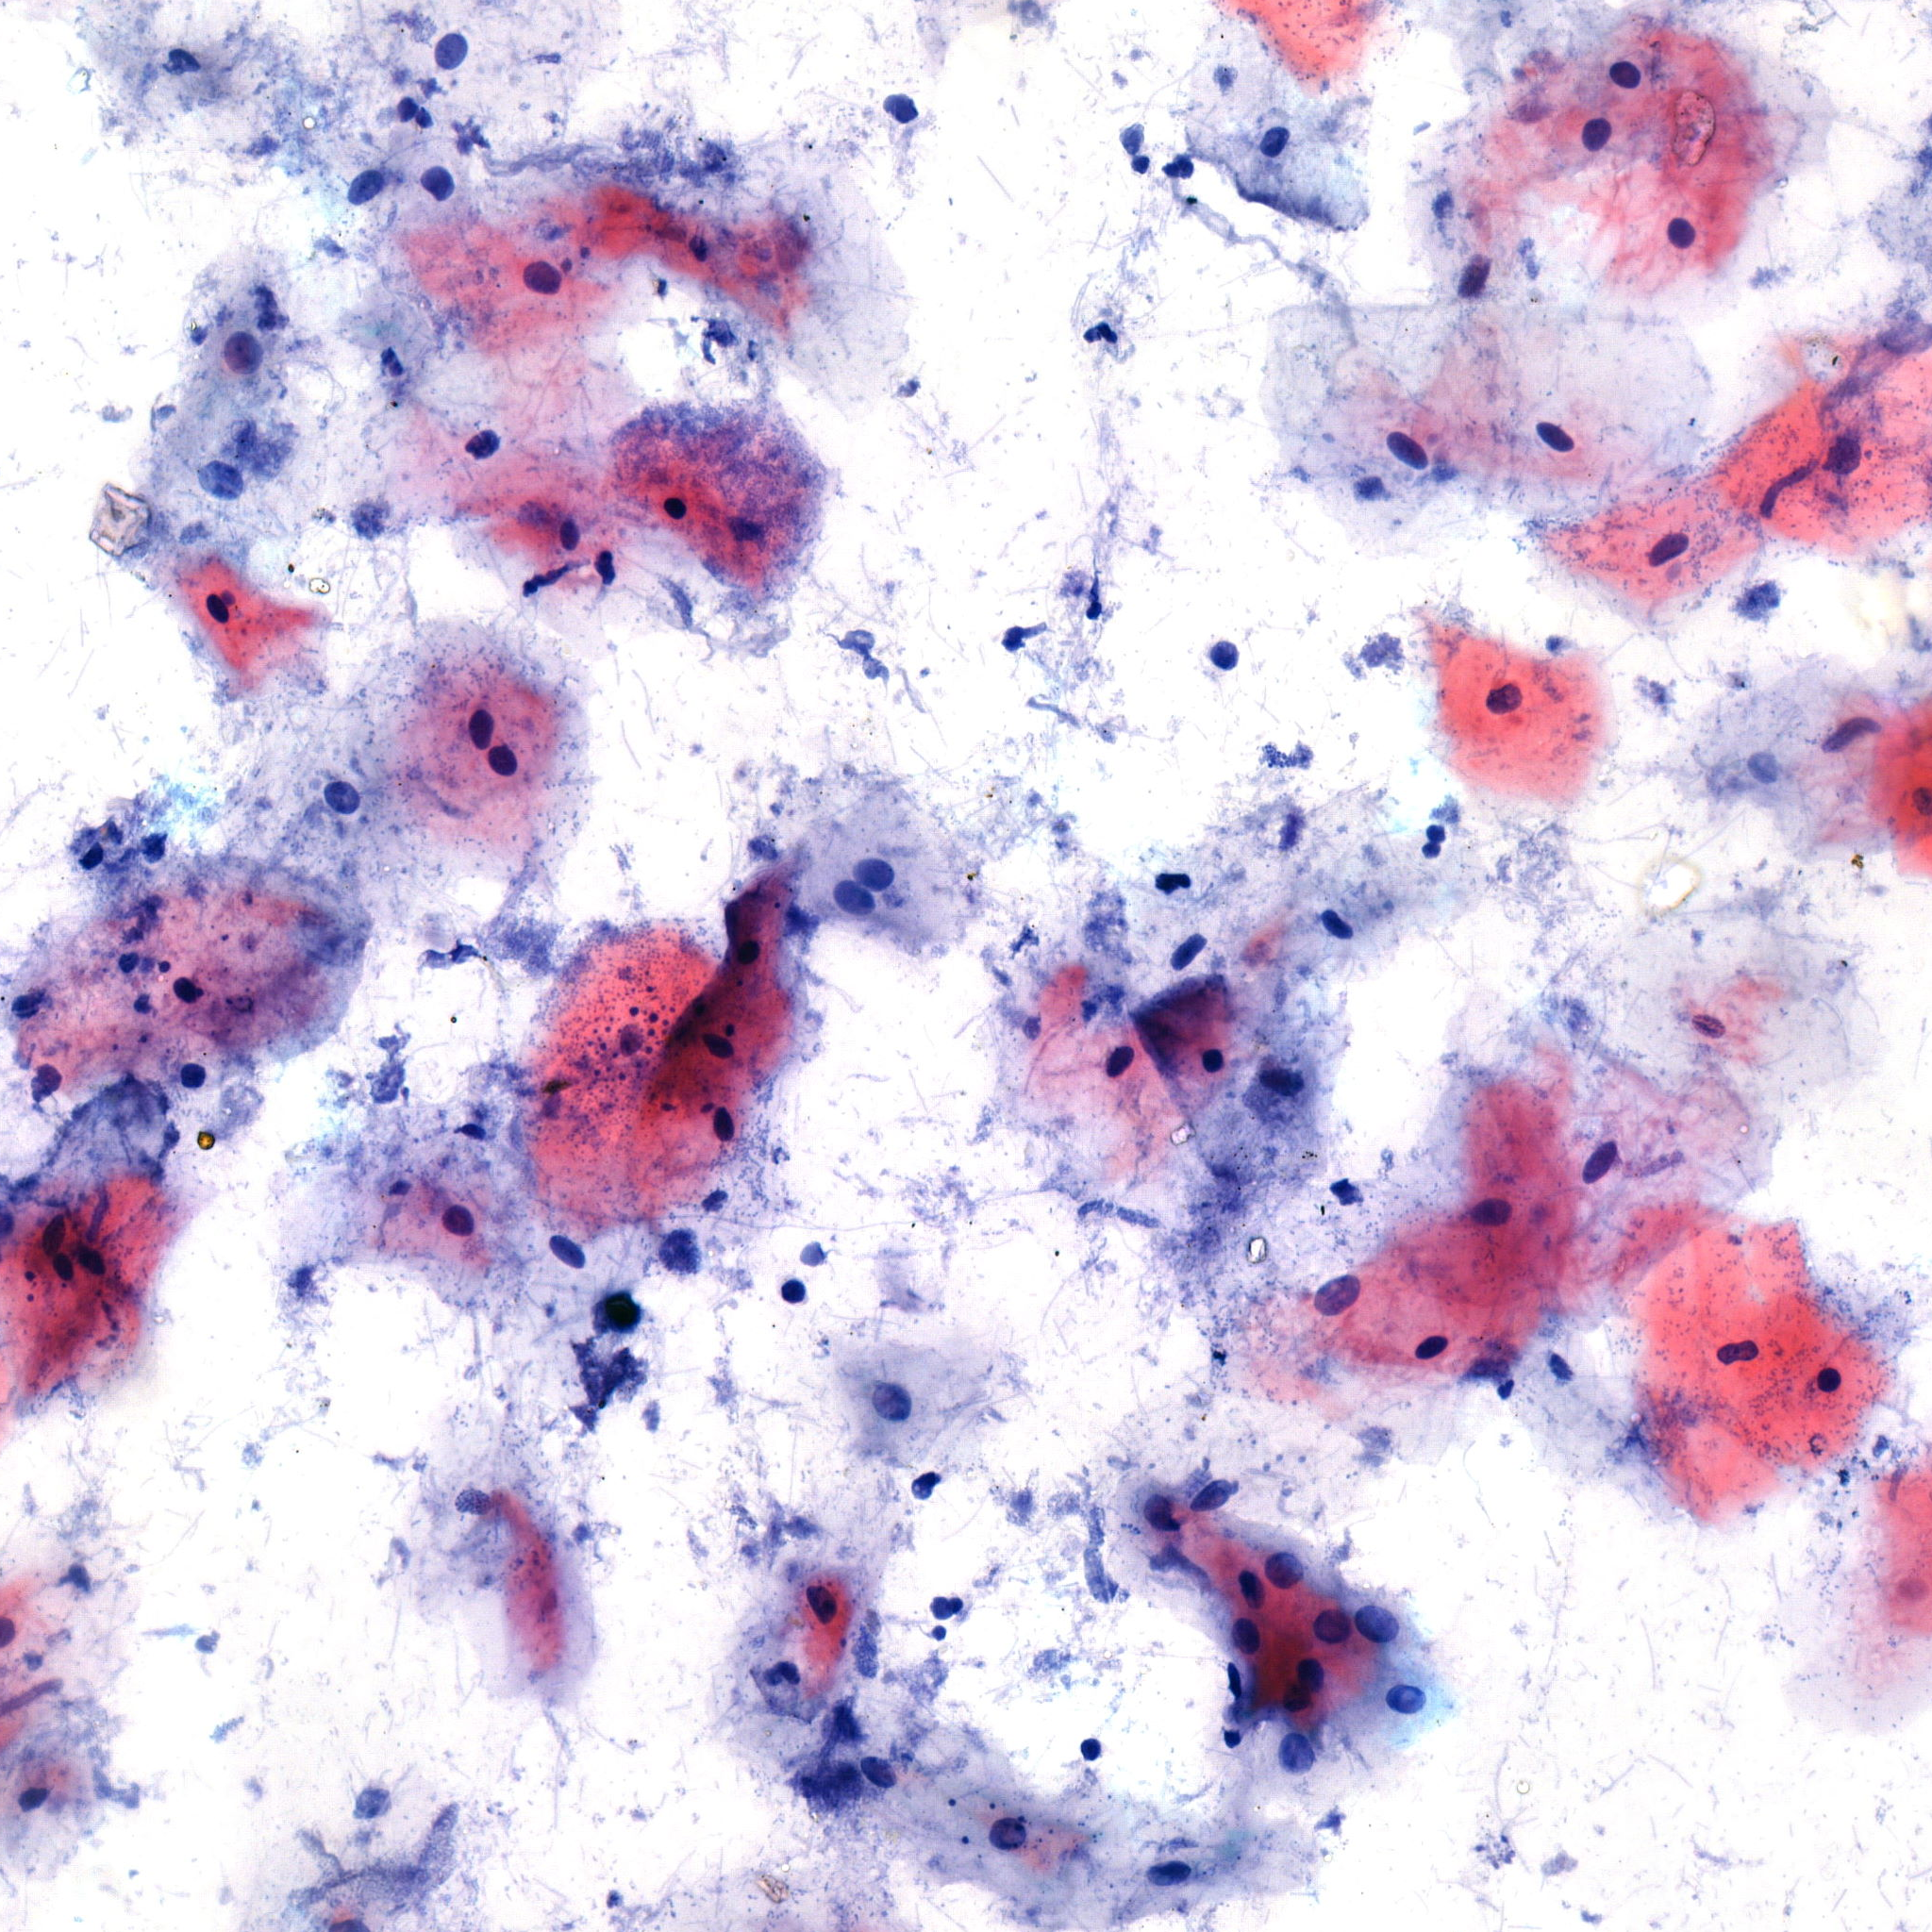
Oral exfoliative cytology (brush sample), Pap stain.
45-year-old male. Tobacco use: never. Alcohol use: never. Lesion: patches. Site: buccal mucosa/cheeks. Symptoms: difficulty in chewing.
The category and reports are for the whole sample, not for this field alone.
Sample category I (scale I to IV): benign squamous cells without atypia.
Patient's initial cytology report: Normal.
Review of this slide: NILM.
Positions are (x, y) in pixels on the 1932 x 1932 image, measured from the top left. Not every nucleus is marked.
Nuclei: (1624, 75); (1596, 134); (437, 183); (1681, 233); (542, 277); (242, 353); (1555, 437); (482, 444); (1407, 450); (1841, 456); (745, 530); (569, 534); (1668, 549); (604, 568); (1503, 698); (481, 728); (502, 760); (1763, 767); (341, 797); (1920, 802); (874, 874); (854, 897); (631, 1041); (718, 1046); (1119, 1061); (723, 1124); (1600, 1162); (1490, 1212); (458, 1220); (53, 1232); (566, 1251); (62, 1267); (1337, 1295); (1737, 1353); (891, 1401); (1284, 1570); (1250, 1589); (822, 1604); (1332, 1625); (1246, 1636); (1312, 1674); (1297, 1699); (33, 1799); (1008, 1833)